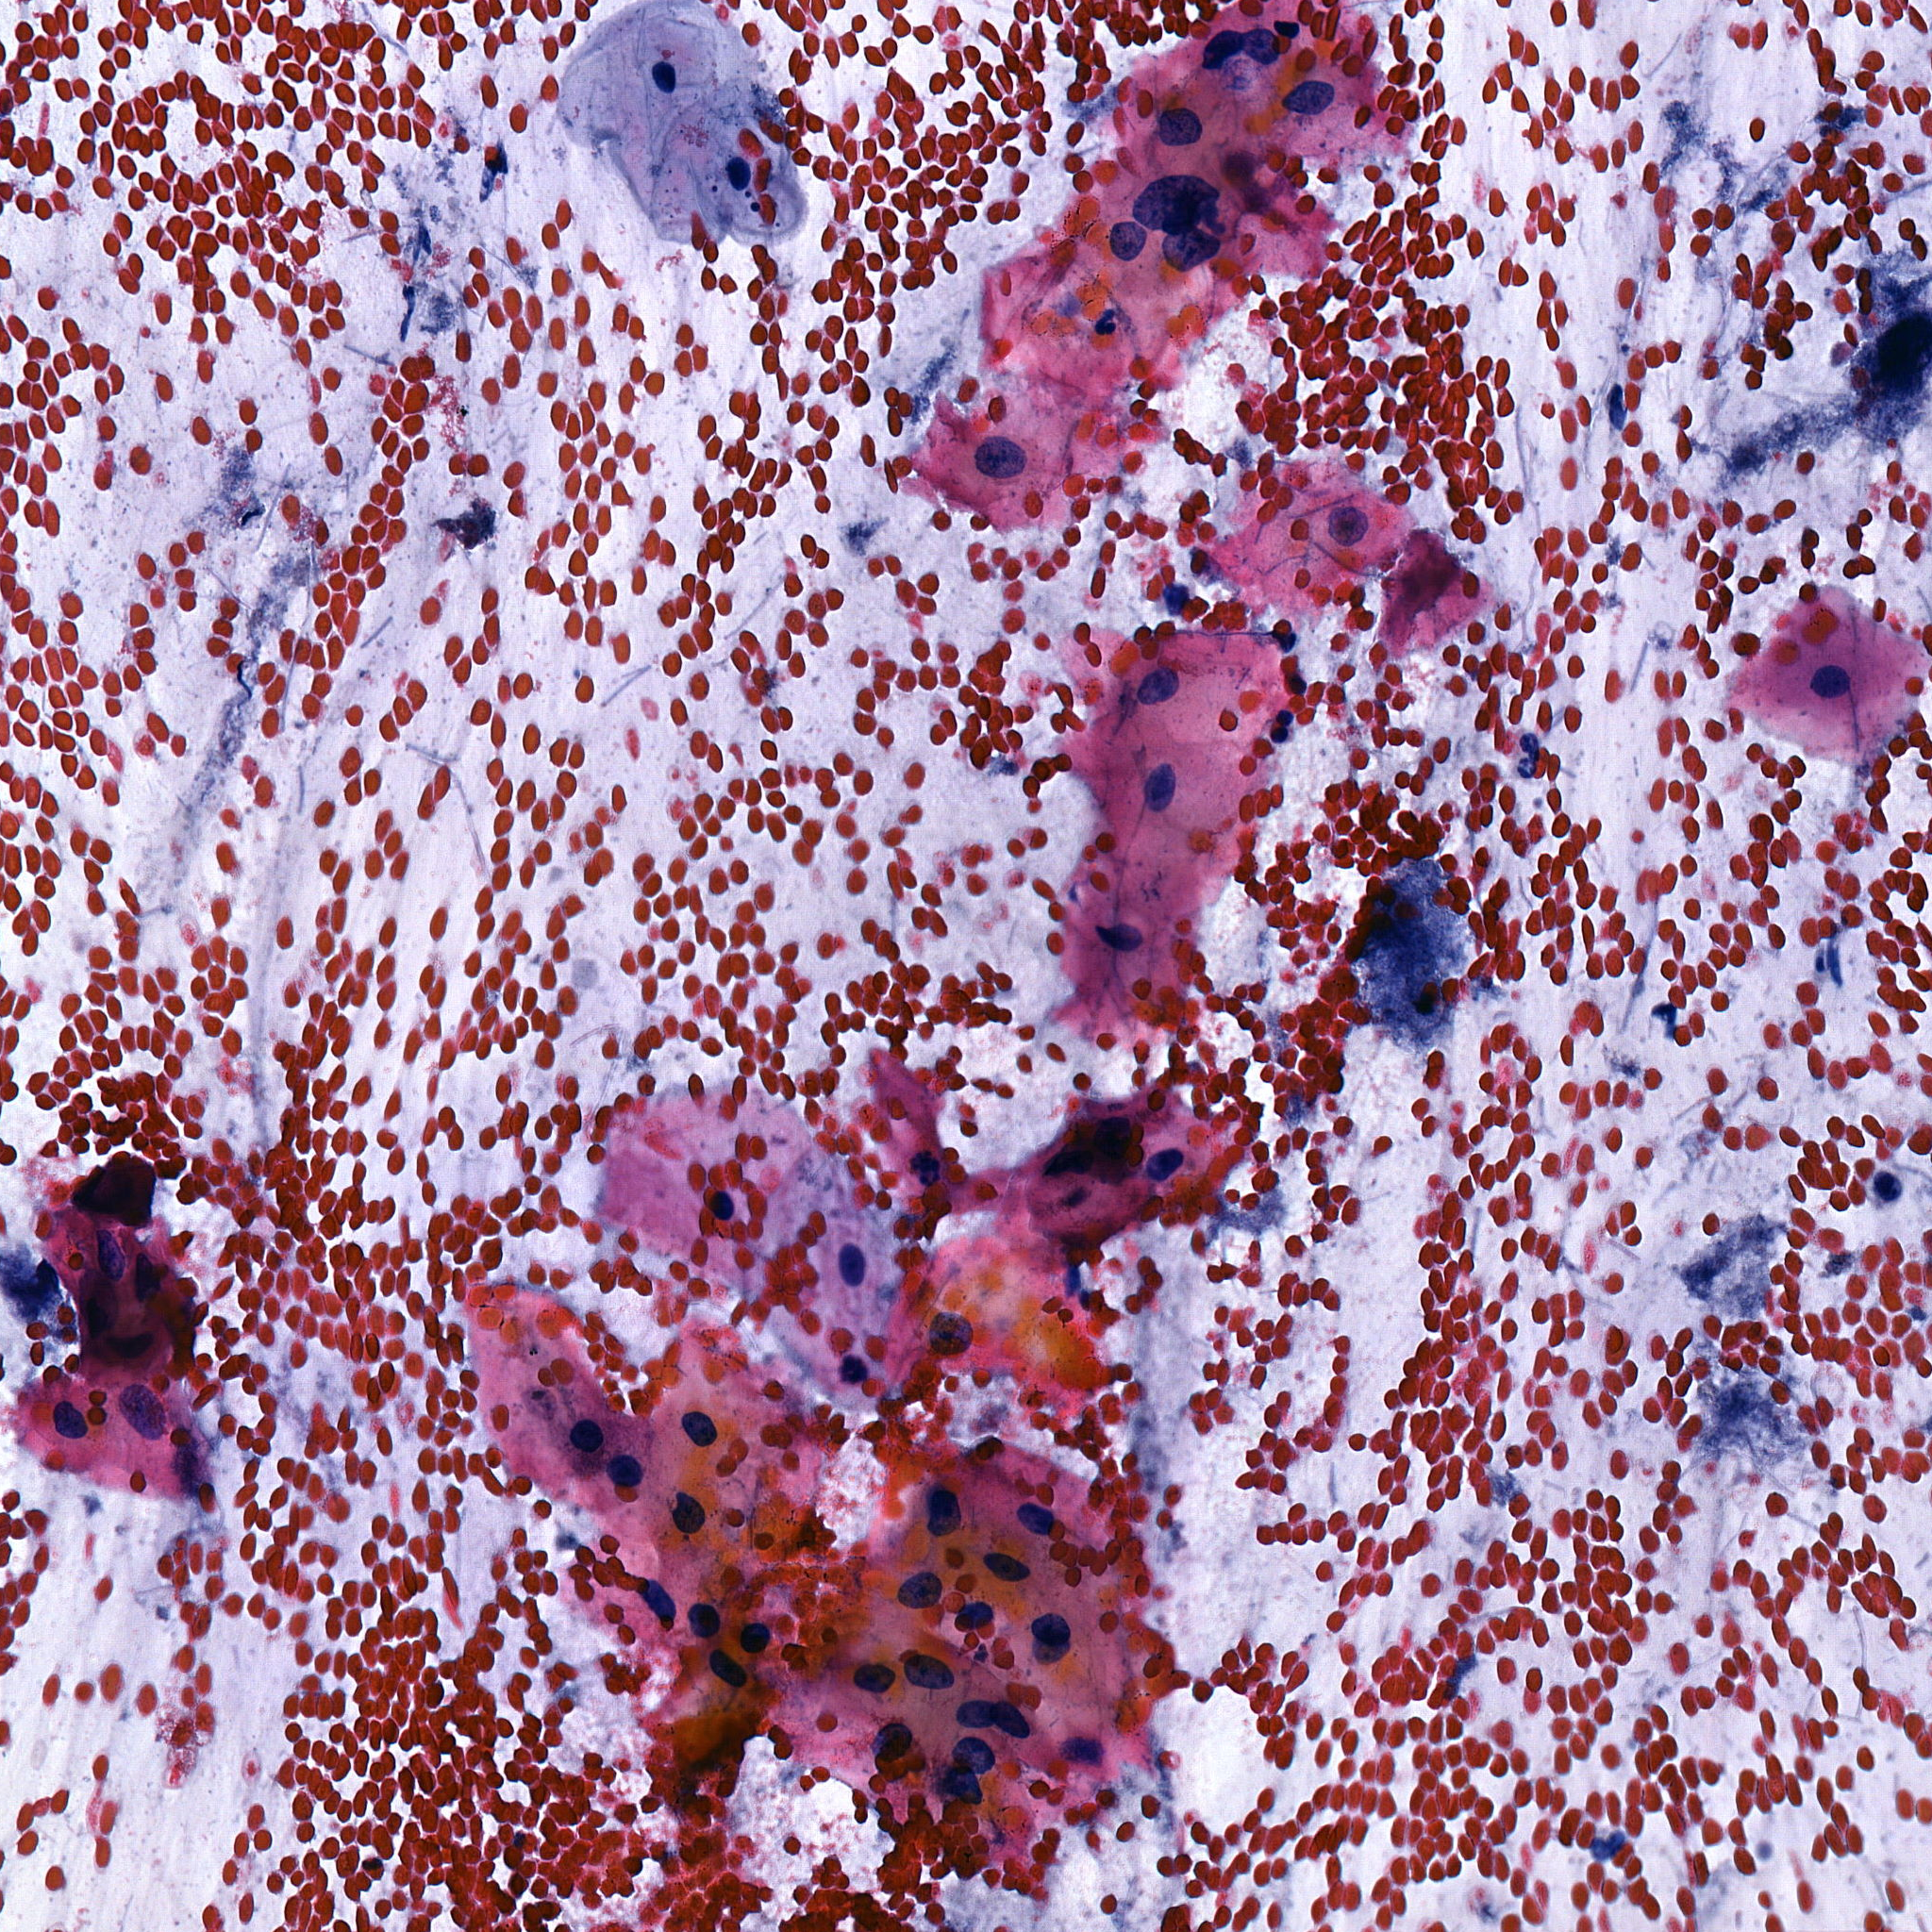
Oral exfoliative cytology (brush sample), Papanicolaou stain.
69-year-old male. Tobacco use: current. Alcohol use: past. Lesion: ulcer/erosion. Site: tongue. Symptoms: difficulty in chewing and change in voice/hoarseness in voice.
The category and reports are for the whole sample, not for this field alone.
Sample category II or III (scale I to IV): changes from mild to suspicious, short of a definite malignant diagnosis.
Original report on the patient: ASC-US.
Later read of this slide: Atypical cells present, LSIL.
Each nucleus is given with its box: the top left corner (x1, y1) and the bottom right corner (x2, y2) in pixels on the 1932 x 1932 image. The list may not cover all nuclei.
Nuclei: x1=1203, y1=30, x2=1242, y2=68; x1=654, y1=63, x2=675, y2=92; x1=1283, y1=80, x2=1334, y2=114; x1=1158, y1=108, x2=1202, y2=145; x1=726, y1=158, x2=750, y2=190; x1=1135, y1=177, x2=1175, y2=228; x1=1109, y1=222, x2=1145, y2=260; x1=1165, y1=231, x2=1218, y2=268; x1=974, y1=436, x2=1025, y2=477; x1=1327, y1=506, x2=1368, y2=545; x1=1810, y1=665, x2=1850, y2=697; x1=1137, y1=667, x2=1178, y2=704; x1=1143, y1=763, x2=1175, y2=811; x1=1095, y1=924, x2=1141, y2=951; x1=1093, y1=1117, x2=1130, y2=1158; x1=1043, y1=1149, x2=1092, y2=1175; x1=1146, y1=1150, x2=1182, y2=1179; x1=709, y1=1192, x2=733, y2=1220; x1=97, y1=1232, x2=125, y2=1277; x1=841, y1=1246, x2=864, y2=1285; x1=928, y1=1312, x2=972, y2=1355; x1=119, y1=1384, x2=164, y2=1436; x1=53, y1=1406, x2=87, y2=1436; x1=681, y1=1411, x2=716, y2=1446; x1=570, y1=1419, x2=603, y2=1452; x1=608, y1=1456, x2=641, y2=1487; x1=926, y1=1486, x2=960, y2=1536; x1=1018, y1=1505, x2=1052, y2=1533; x1=983, y1=1553, x2=1029, y2=1581; x1=898, y1=1573, x2=942, y2=1608; x1=641, y1=1579, x2=675, y2=1628; x1=957, y1=1602, x2=992, y2=1629; x1=688, y1=1603, x2=720, y2=1637; x1=1032, y1=1614, x2=1071, y2=1650; x1=741, y1=1624, x2=770, y2=1652; x1=709, y1=1649, x2=746, y2=1687; x1=904, y1=1653, x2=954, y2=1689; x1=855, y1=1664, x2=895, y2=1692; x1=958, y1=1702, x2=993, y2=1727; x1=991, y1=1704, x2=1028, y2=1737; x1=872, y1=1723, x2=912, y2=1761; x1=954, y1=1739, x2=993, y2=1772